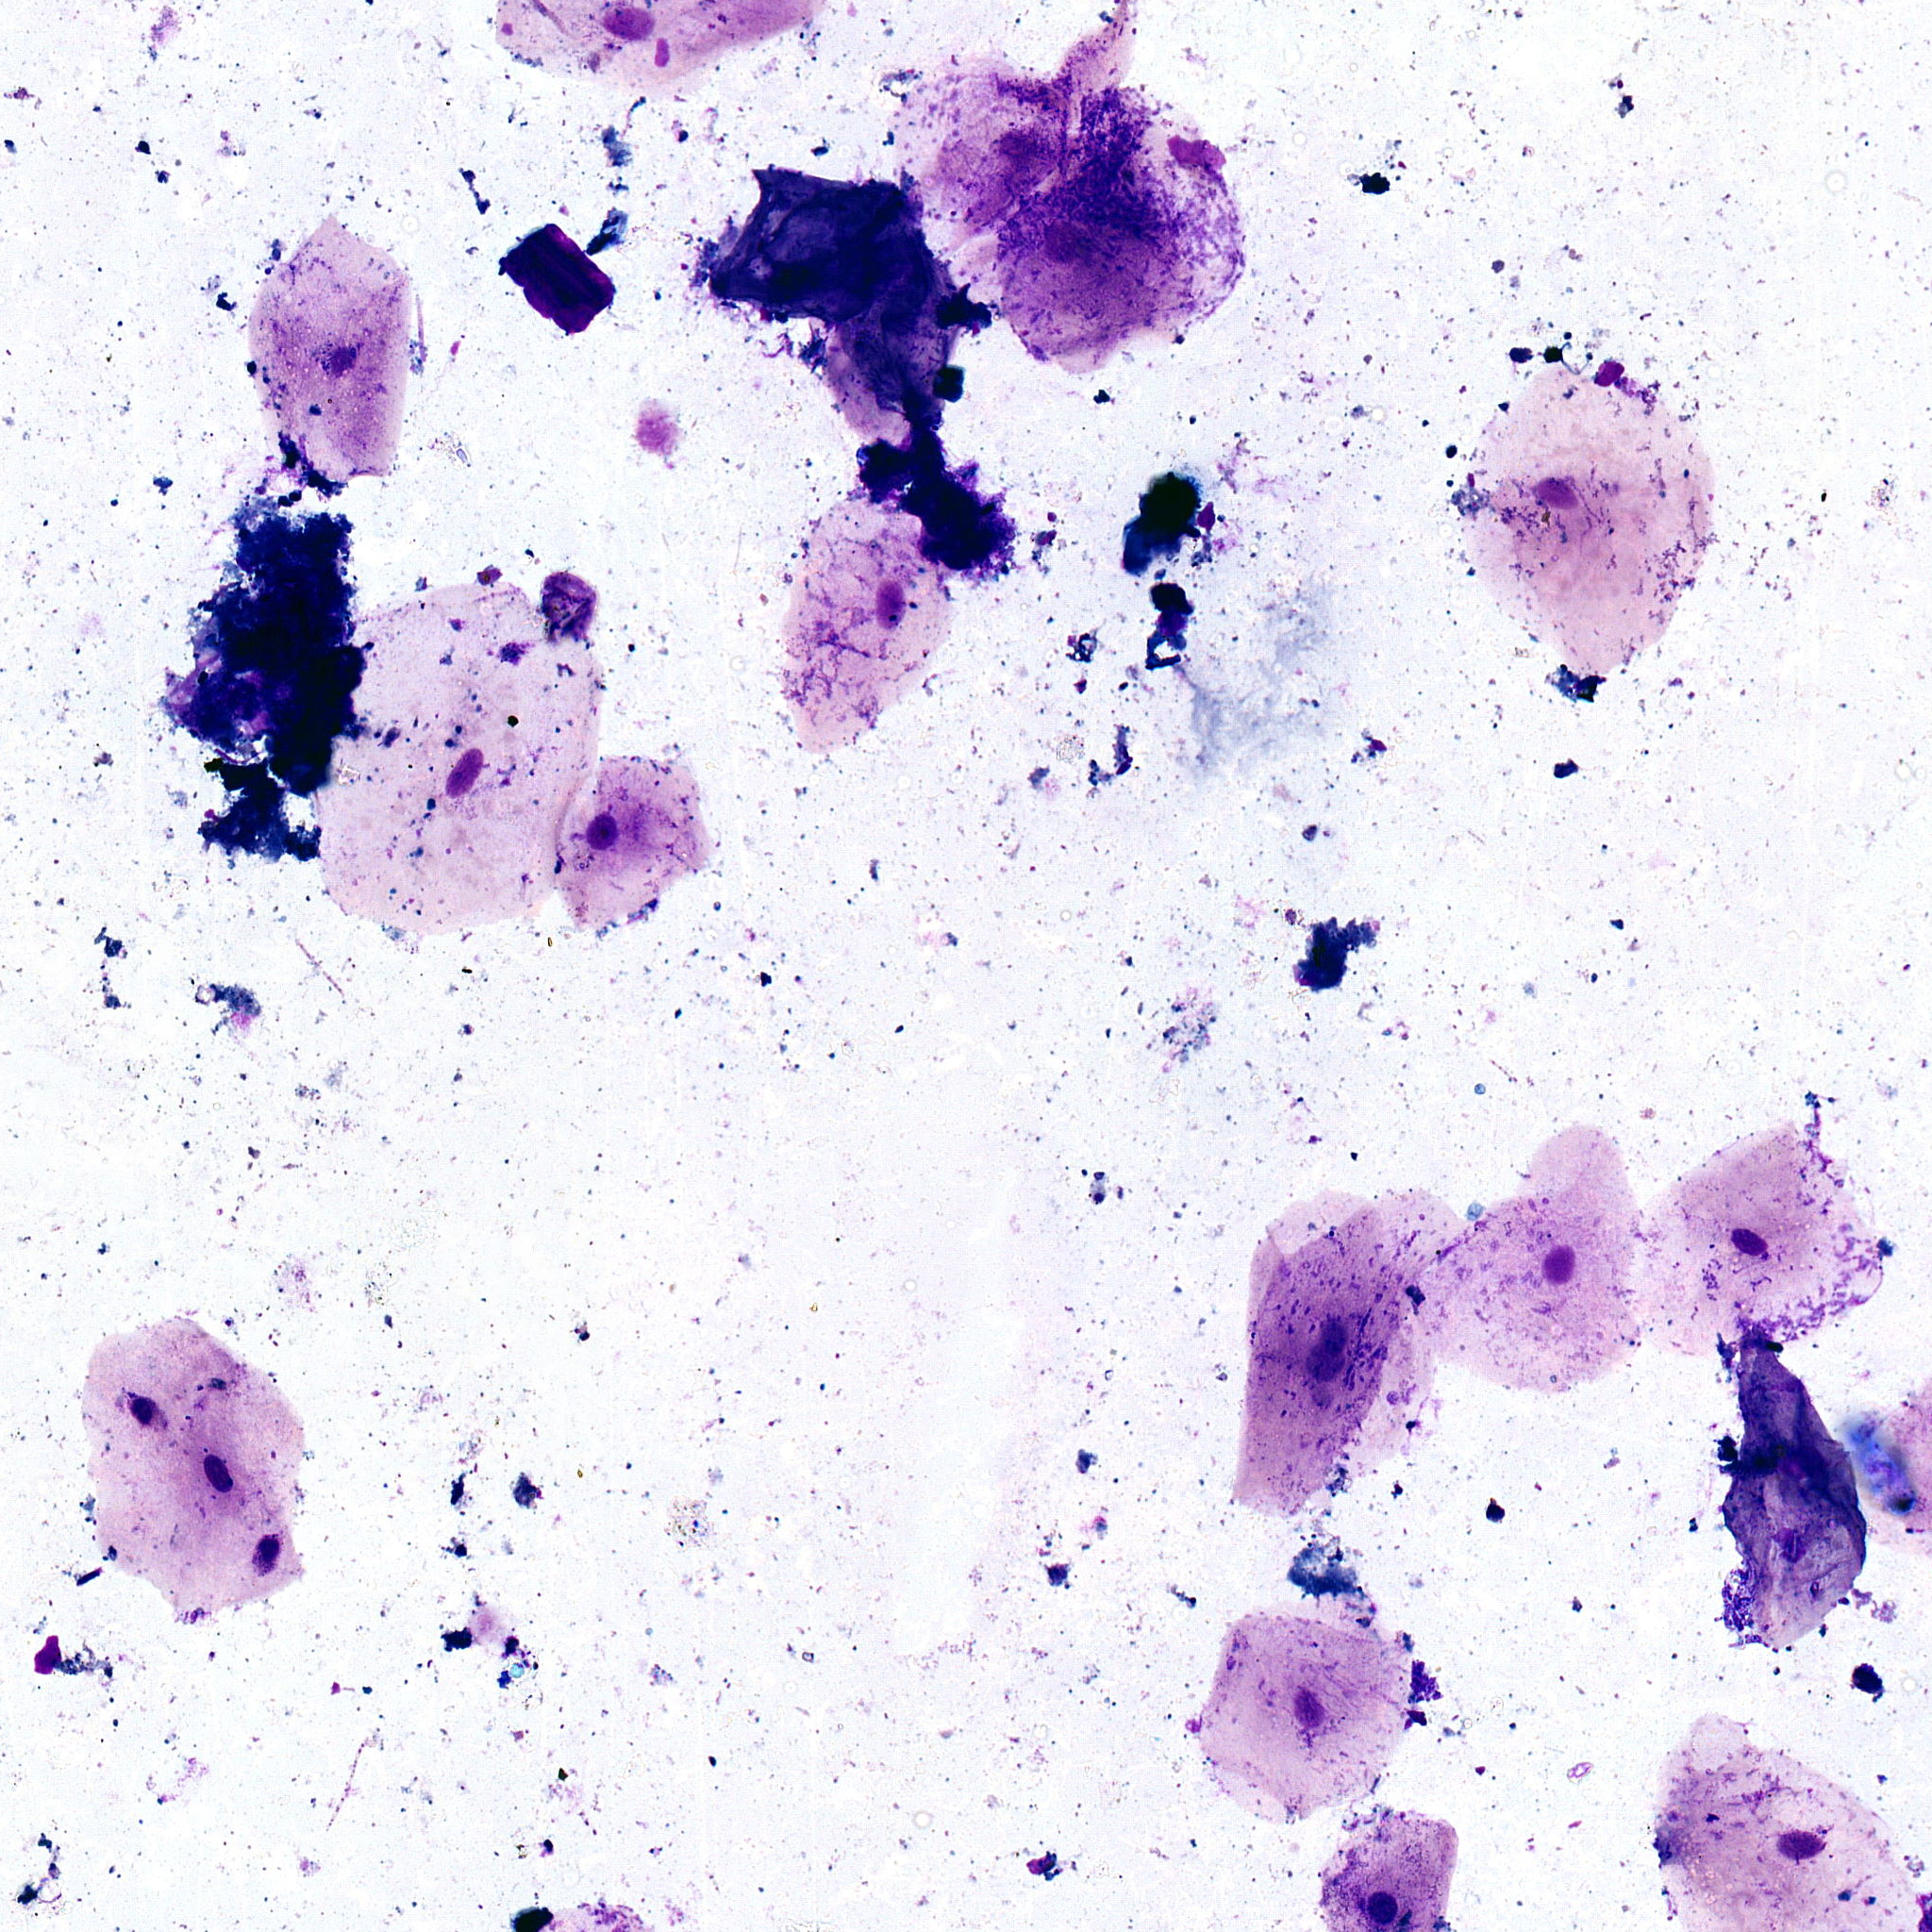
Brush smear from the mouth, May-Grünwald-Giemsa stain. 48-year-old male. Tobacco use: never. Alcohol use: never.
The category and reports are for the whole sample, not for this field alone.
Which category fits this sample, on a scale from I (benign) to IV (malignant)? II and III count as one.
Category I: normal or benign squamous epithelial cells, no cytological atypia.
Patient's initial cytology report: Normal.
Review of this slide: NILM.
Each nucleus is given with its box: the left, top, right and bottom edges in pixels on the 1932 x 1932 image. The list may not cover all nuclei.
Nuclei: left=601, top=6, right=658, bottom=42; left=997, top=127, right=1039, bottom=164; left=1044, top=222, right=1086, bottom=265; left=330, top=344, right=358, bottom=376; left=1536, top=478, right=1579, bottom=511; left=874, top=580, right=905, bottom=630; left=446, top=748, right=484, bottom=798; left=586, top=812, right=616, bottom=848; left=1730, top=1229, right=1768, bottom=1257; left=1542, top=1245, right=1574, bottom=1286; left=1321, top=1318, right=1347, bottom=1357; left=1305, top=1344, right=1344, bottom=1380; left=129, top=1396, right=157, bottom=1424; left=203, top=1455, right=232, bottom=1492; left=1774, top=1526, right=1807, bottom=1562; left=253, top=1533, right=281, bottom=1572; left=1293, top=1684, right=1324, bottom=1731; left=1775, top=1830, right=1825, bottom=1859; left=1367, top=1891, right=1399, bottom=1925